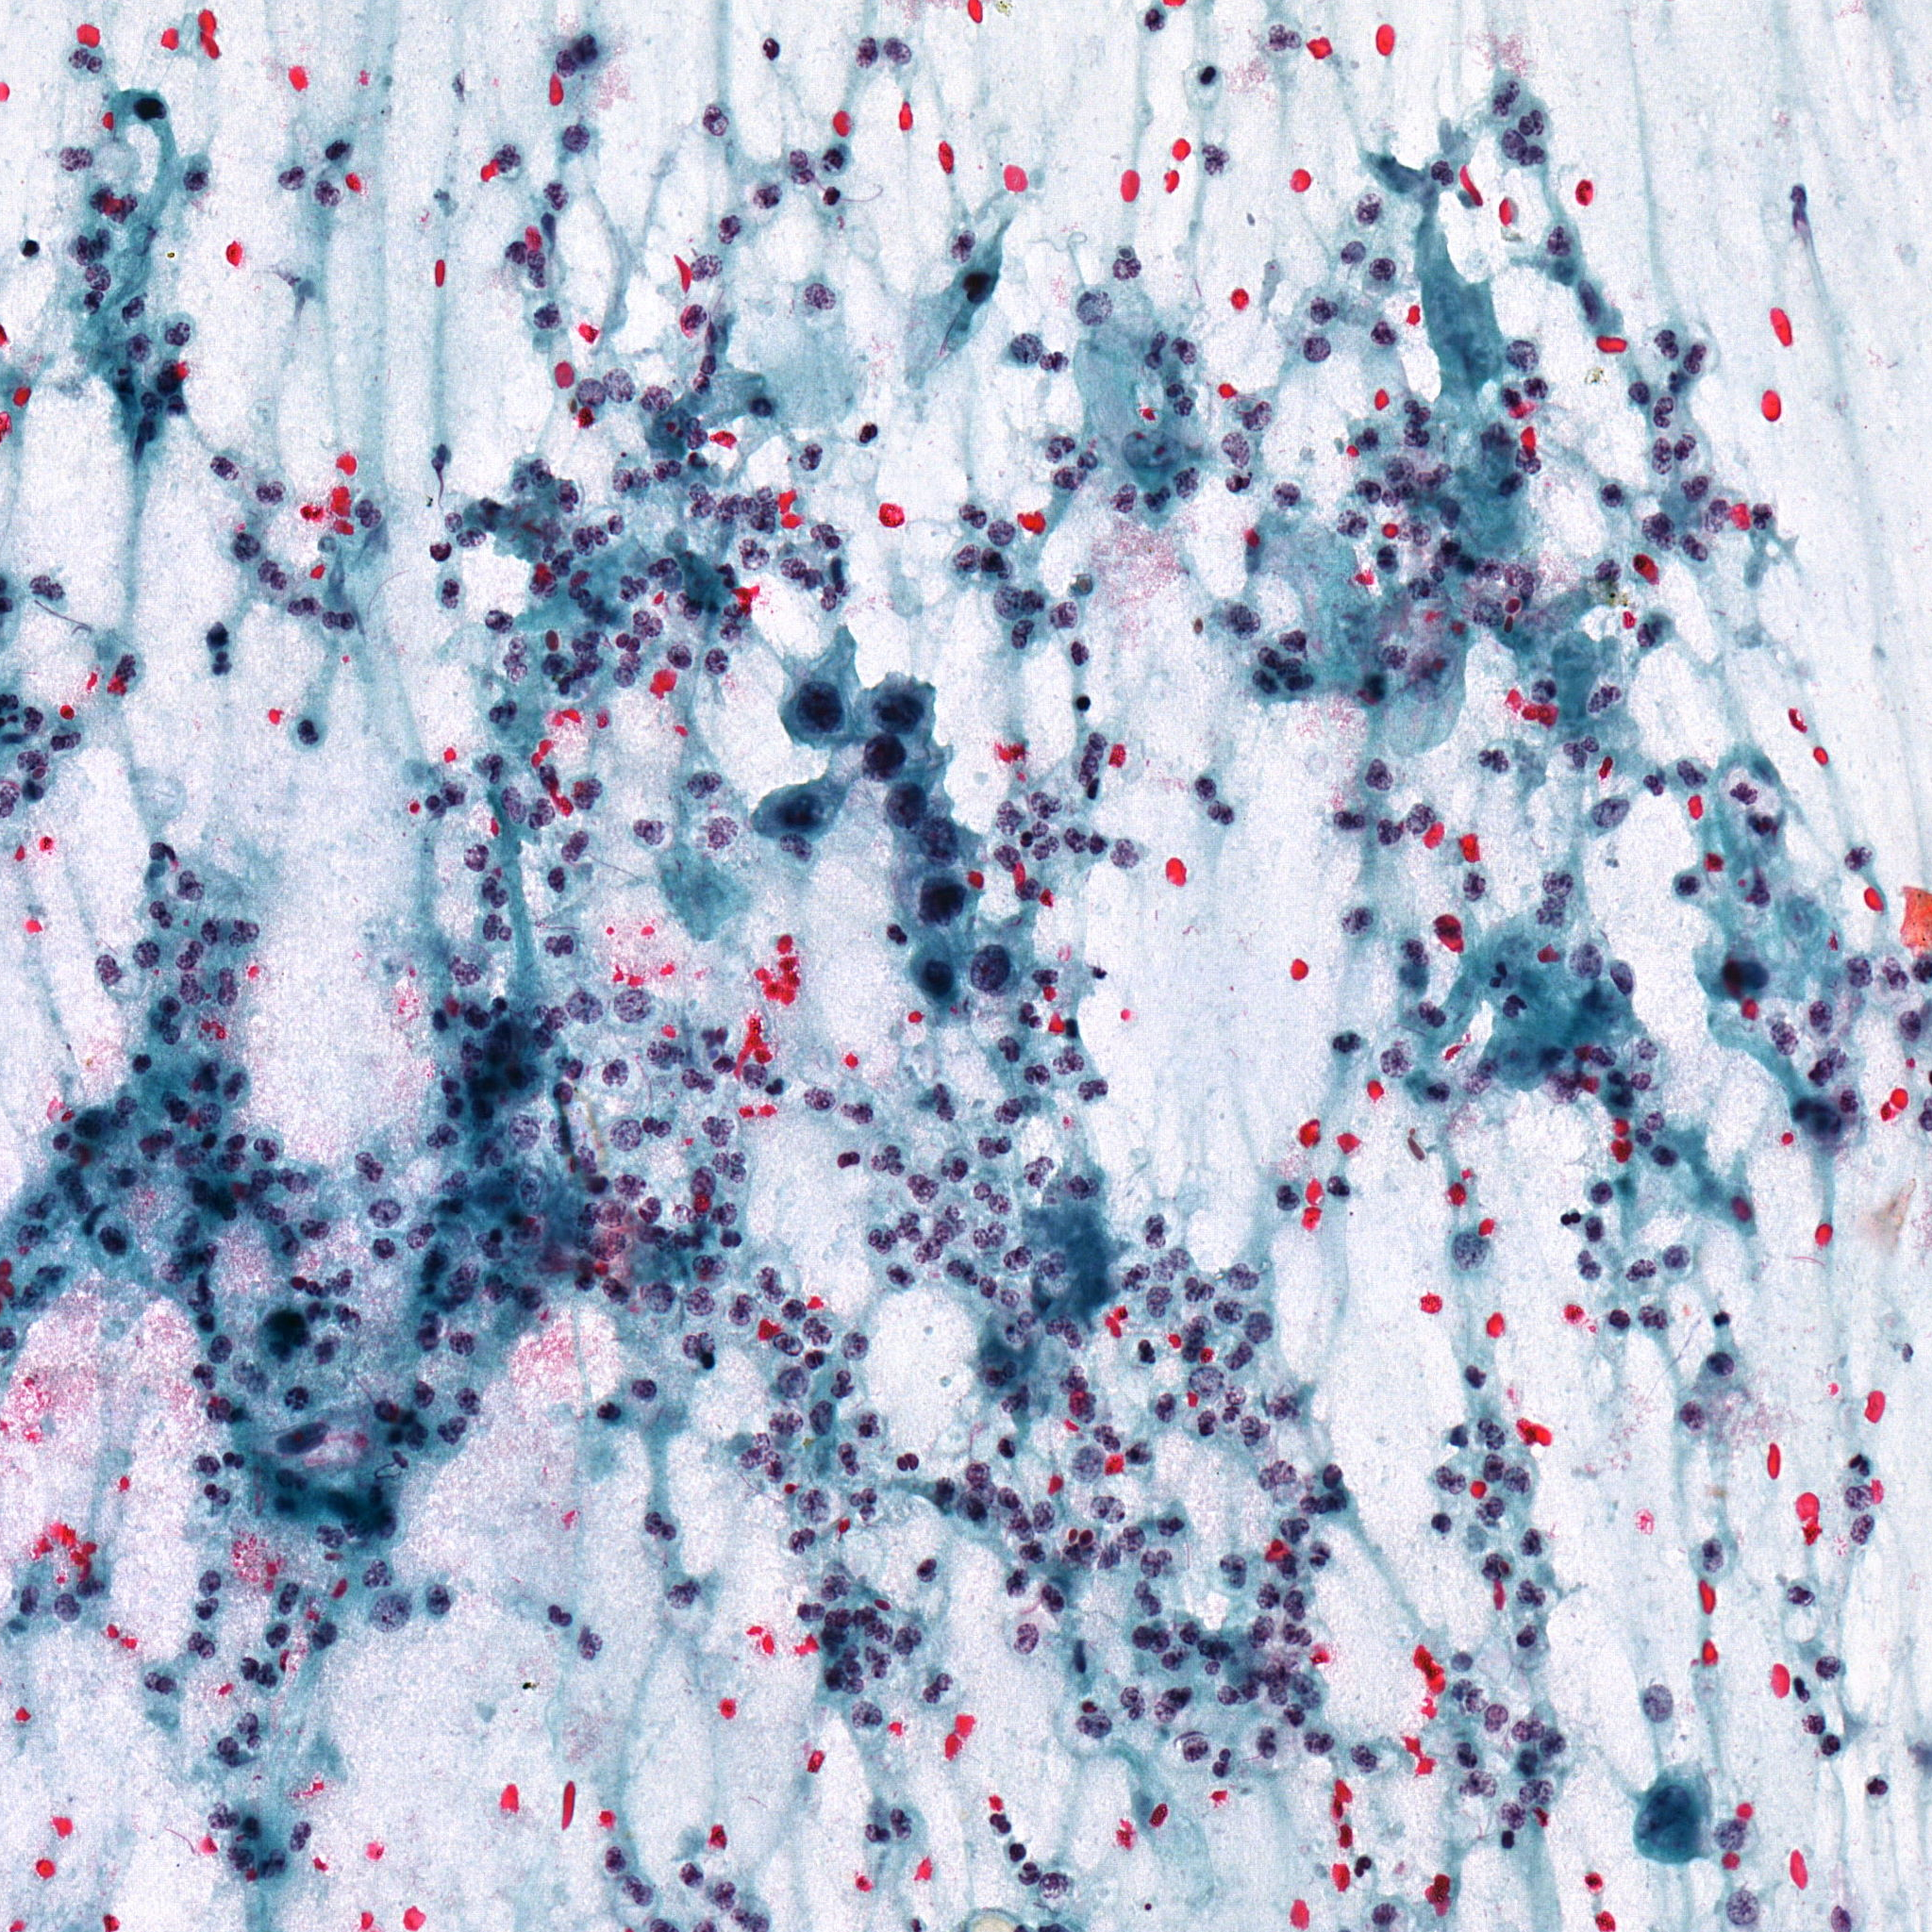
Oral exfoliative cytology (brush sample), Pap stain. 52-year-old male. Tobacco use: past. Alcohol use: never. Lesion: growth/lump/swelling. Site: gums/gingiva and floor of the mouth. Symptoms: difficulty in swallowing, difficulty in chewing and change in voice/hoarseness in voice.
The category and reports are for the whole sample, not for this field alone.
Sample category IV (scale I to IV): malignant cells.
Patient's initial cytology report: Squamous cell carcinoma.
Review of this slide: Bizarre cells, multinucleation, notched nucleus, eosinophilic prominent nucleoli, tadpole cells are present; SCC.
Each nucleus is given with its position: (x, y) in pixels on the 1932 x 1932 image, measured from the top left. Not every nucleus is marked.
Nuclei: (1150, 450); (1431, 671); (821, 706); (898, 713); (884, 757); (906, 806); (799, 812); (1611, 813); (940, 843); (942, 900); (1587, 964); (991, 969); (936, 979); (632, 1007); (584, 1008)